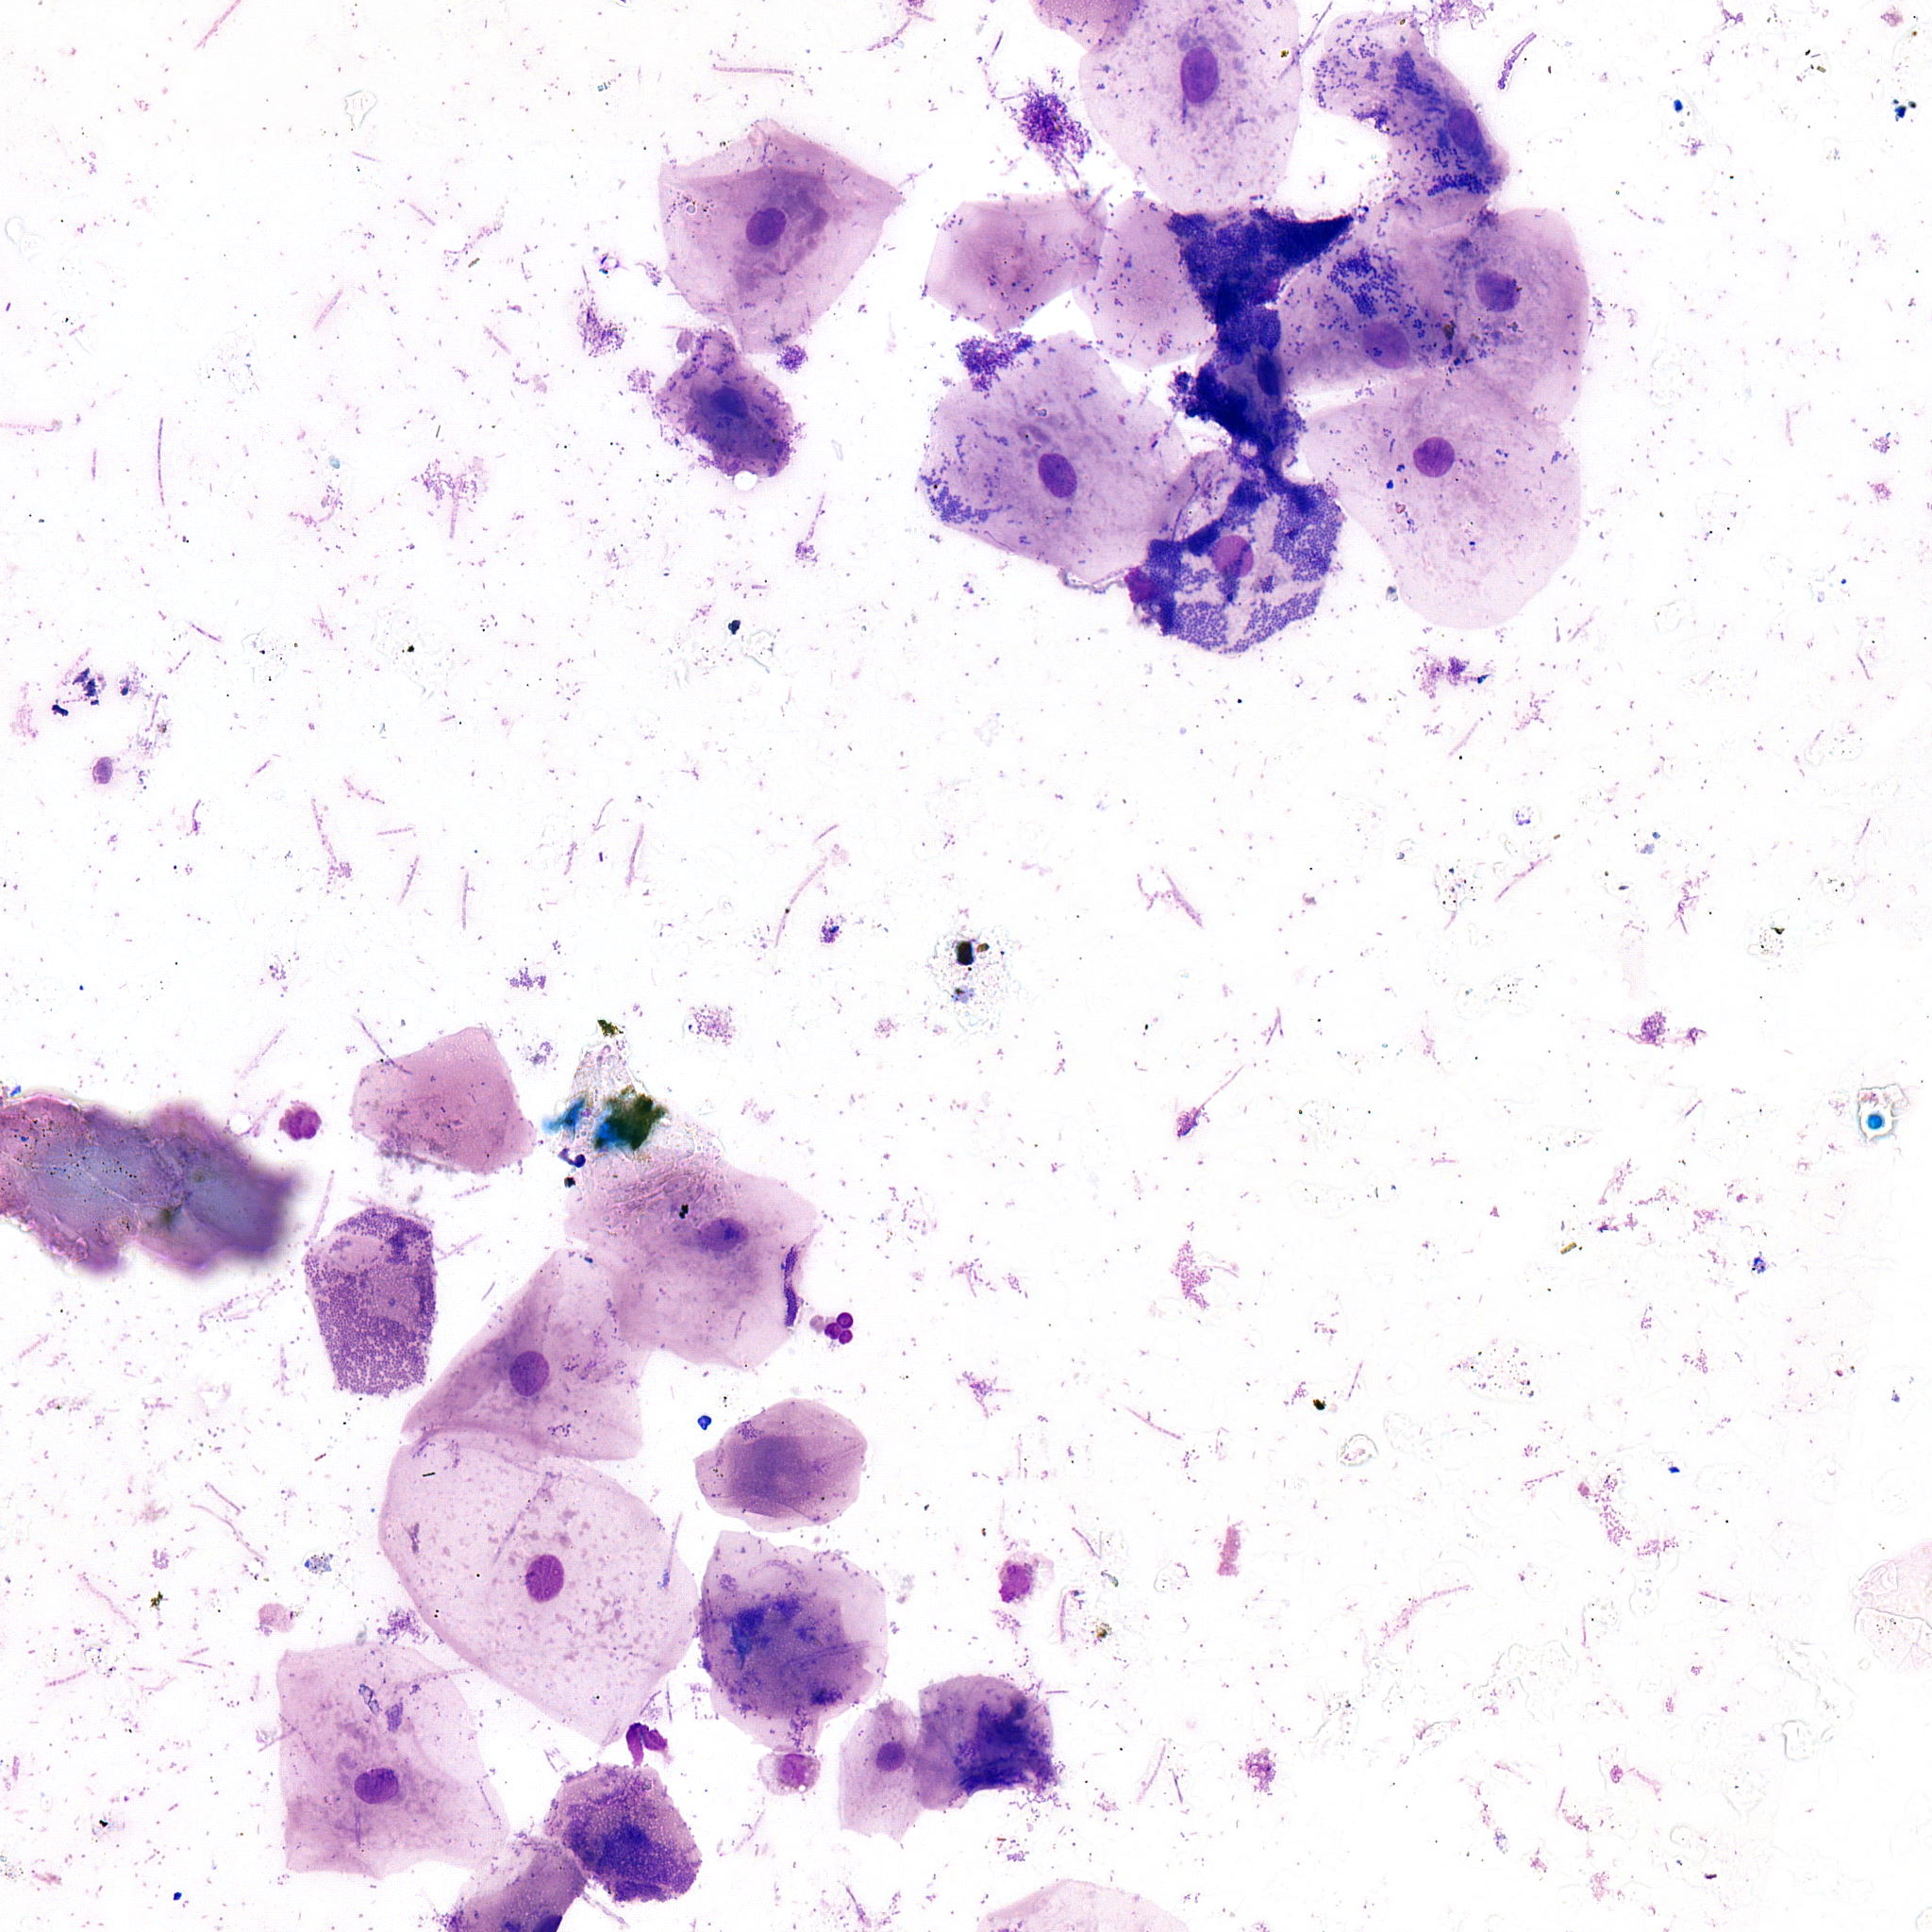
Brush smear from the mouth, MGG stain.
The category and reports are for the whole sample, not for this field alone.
The sample was graded category I on a scale from I to IV: normal or benign squamous epithelial cells, no cytological atypia.
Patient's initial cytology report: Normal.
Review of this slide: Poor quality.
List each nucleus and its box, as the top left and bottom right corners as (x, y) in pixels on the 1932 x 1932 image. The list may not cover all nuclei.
Nuclei: (1180, 46), (1219, 103); (746, 208), (786, 244); (1474, 270), (1522, 310); (1361, 319), (1409, 367); (1412, 437), (1455, 476); (1038, 453), (1076, 497); (1207, 534), (1253, 579); (702, 1218), (750, 1251); (509, 1351), (549, 1394); (525, 1555), (563, 1601); (875, 1740), (907, 1771); (356, 1769), (400, 1803)